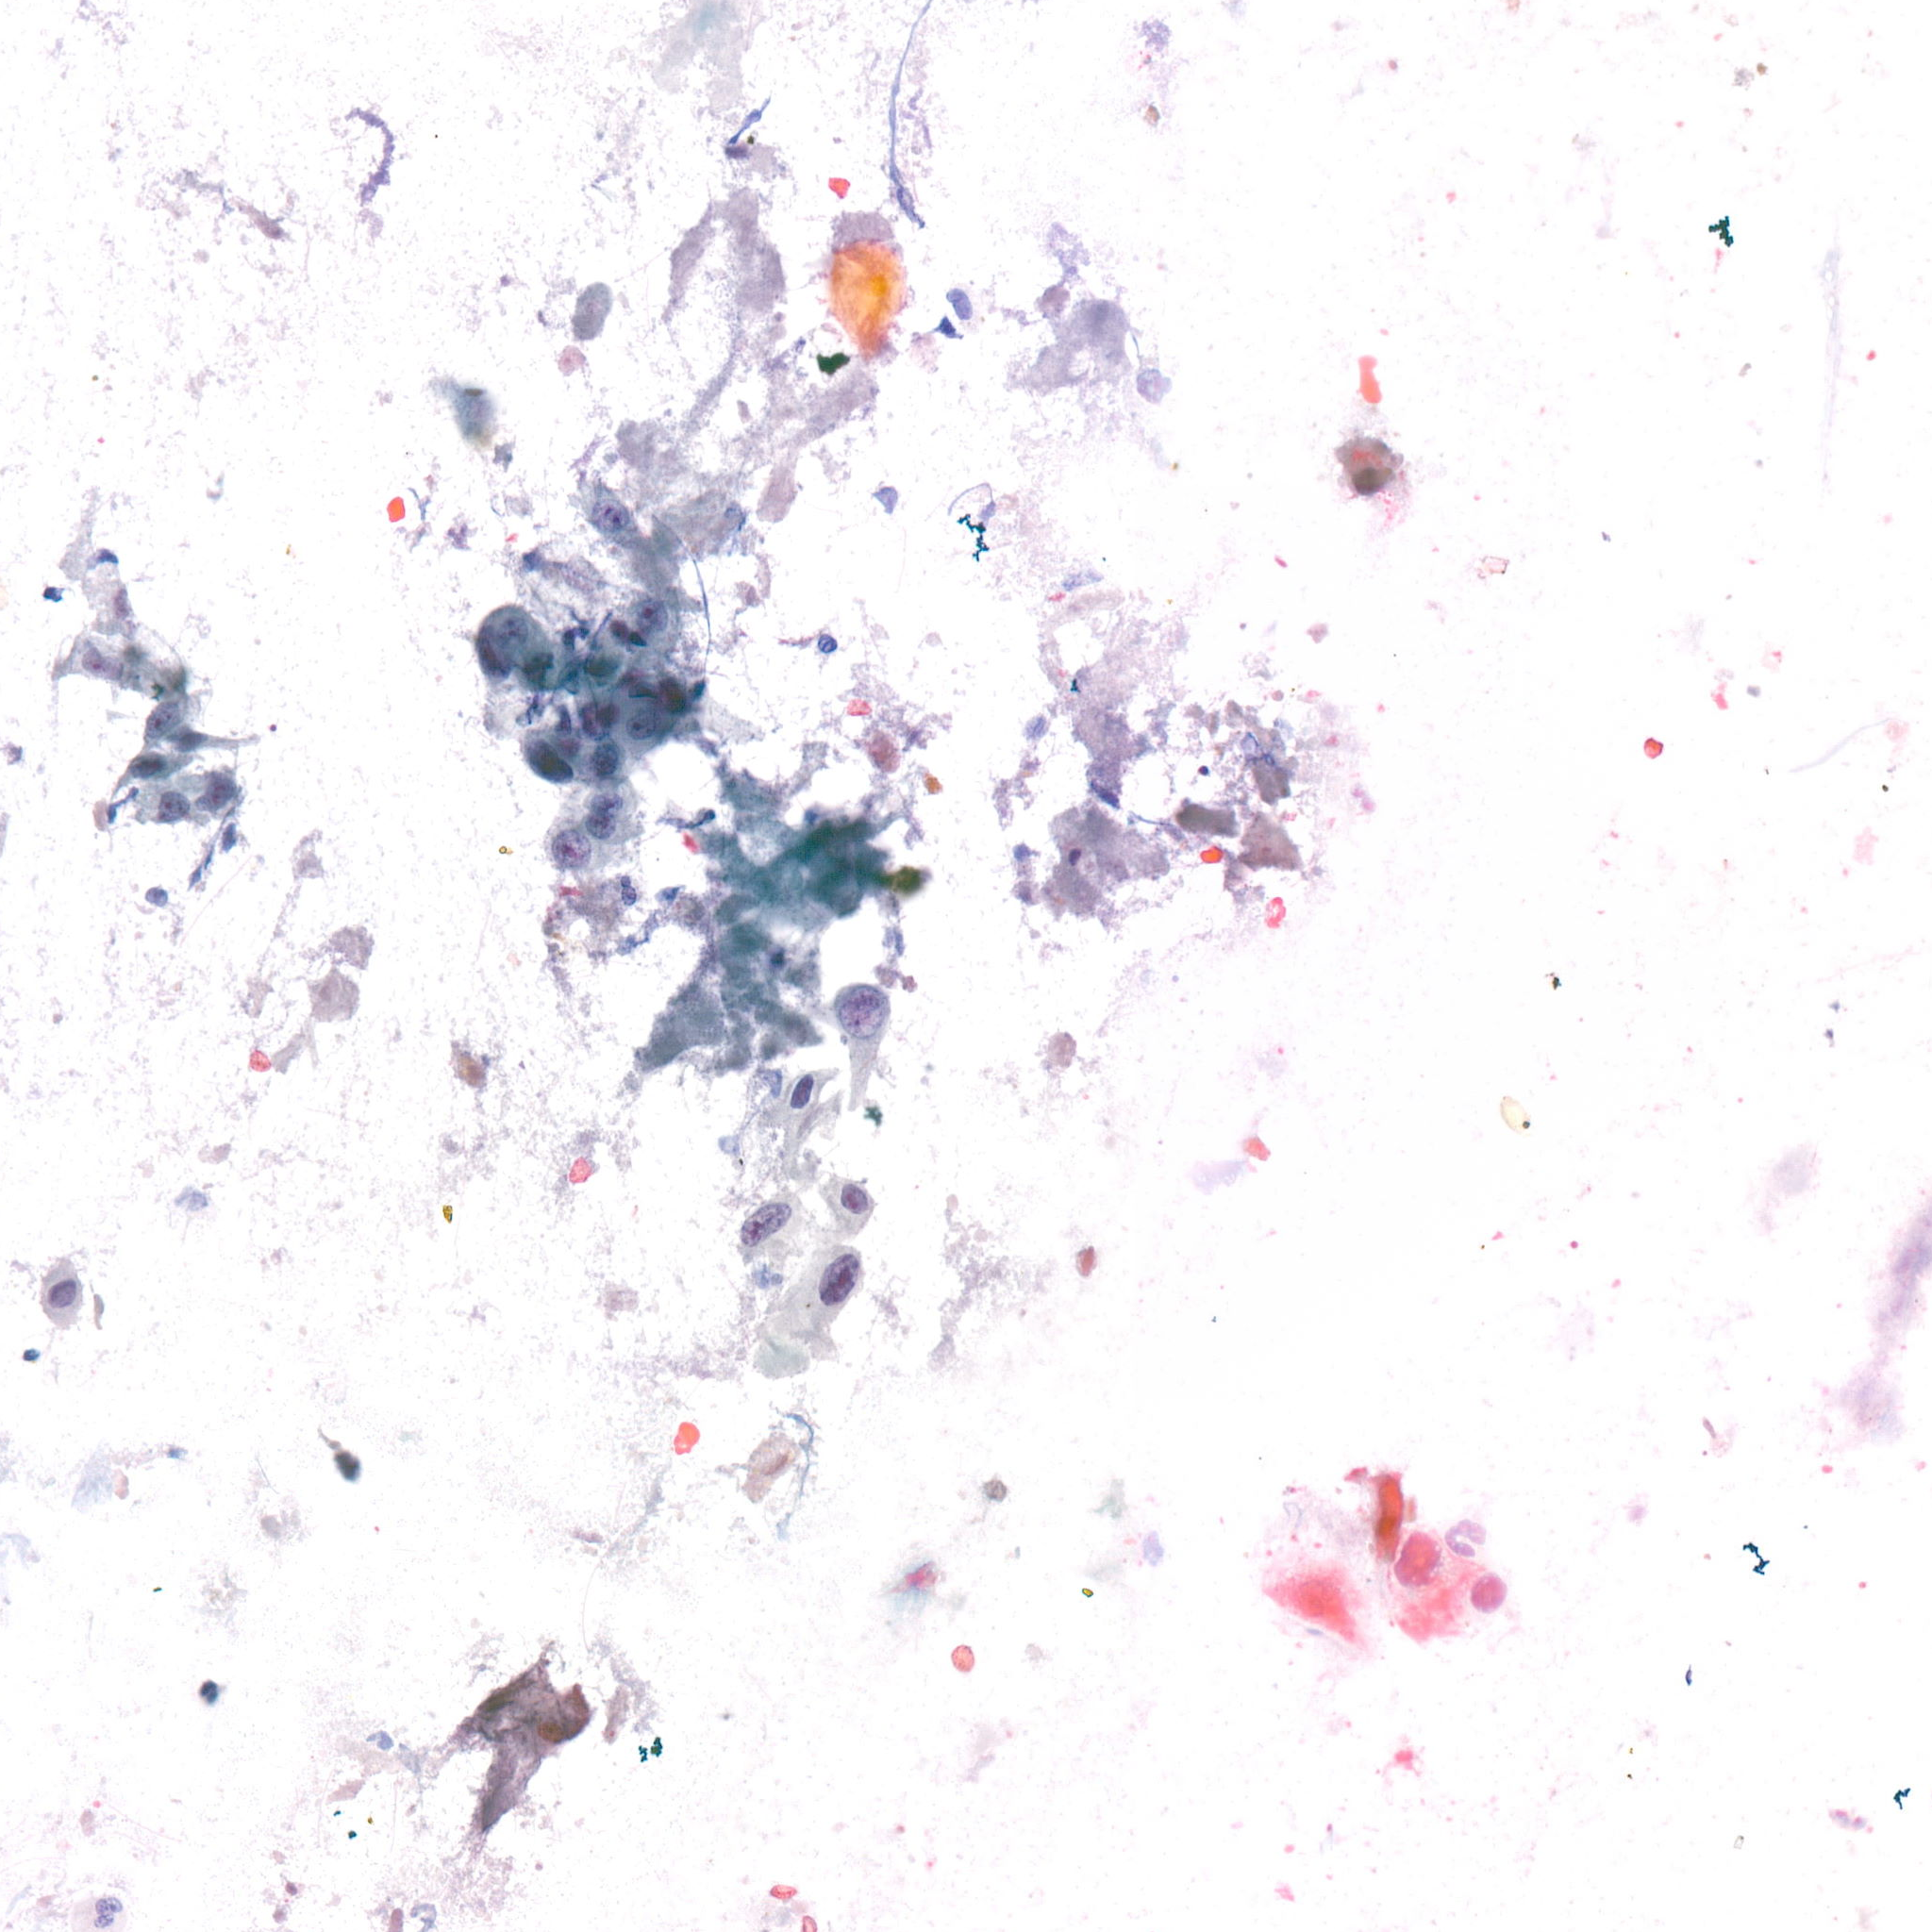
Oral brush cytology, Pap stain.
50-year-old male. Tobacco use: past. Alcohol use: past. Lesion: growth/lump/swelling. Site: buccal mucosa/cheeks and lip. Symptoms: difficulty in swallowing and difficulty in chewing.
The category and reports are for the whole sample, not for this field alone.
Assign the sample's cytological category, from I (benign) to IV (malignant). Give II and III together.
Category IV: malignant cells with marked atypia.
Patient's initial cytology report: Squamous cell carcinoma.
Review of this slide: Malignant cells are present; SCC.
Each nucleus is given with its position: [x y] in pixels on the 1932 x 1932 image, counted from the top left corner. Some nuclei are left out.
Nuclei: [612 515]; [503 643]; [103 664]; [161 723]; [640 726]; [550 763]; [149 766]; [174 808]; [601 825]; [571 849]; [862 1012]; [855 1198]; [766 1224]; [840 1278]; [63 1293]